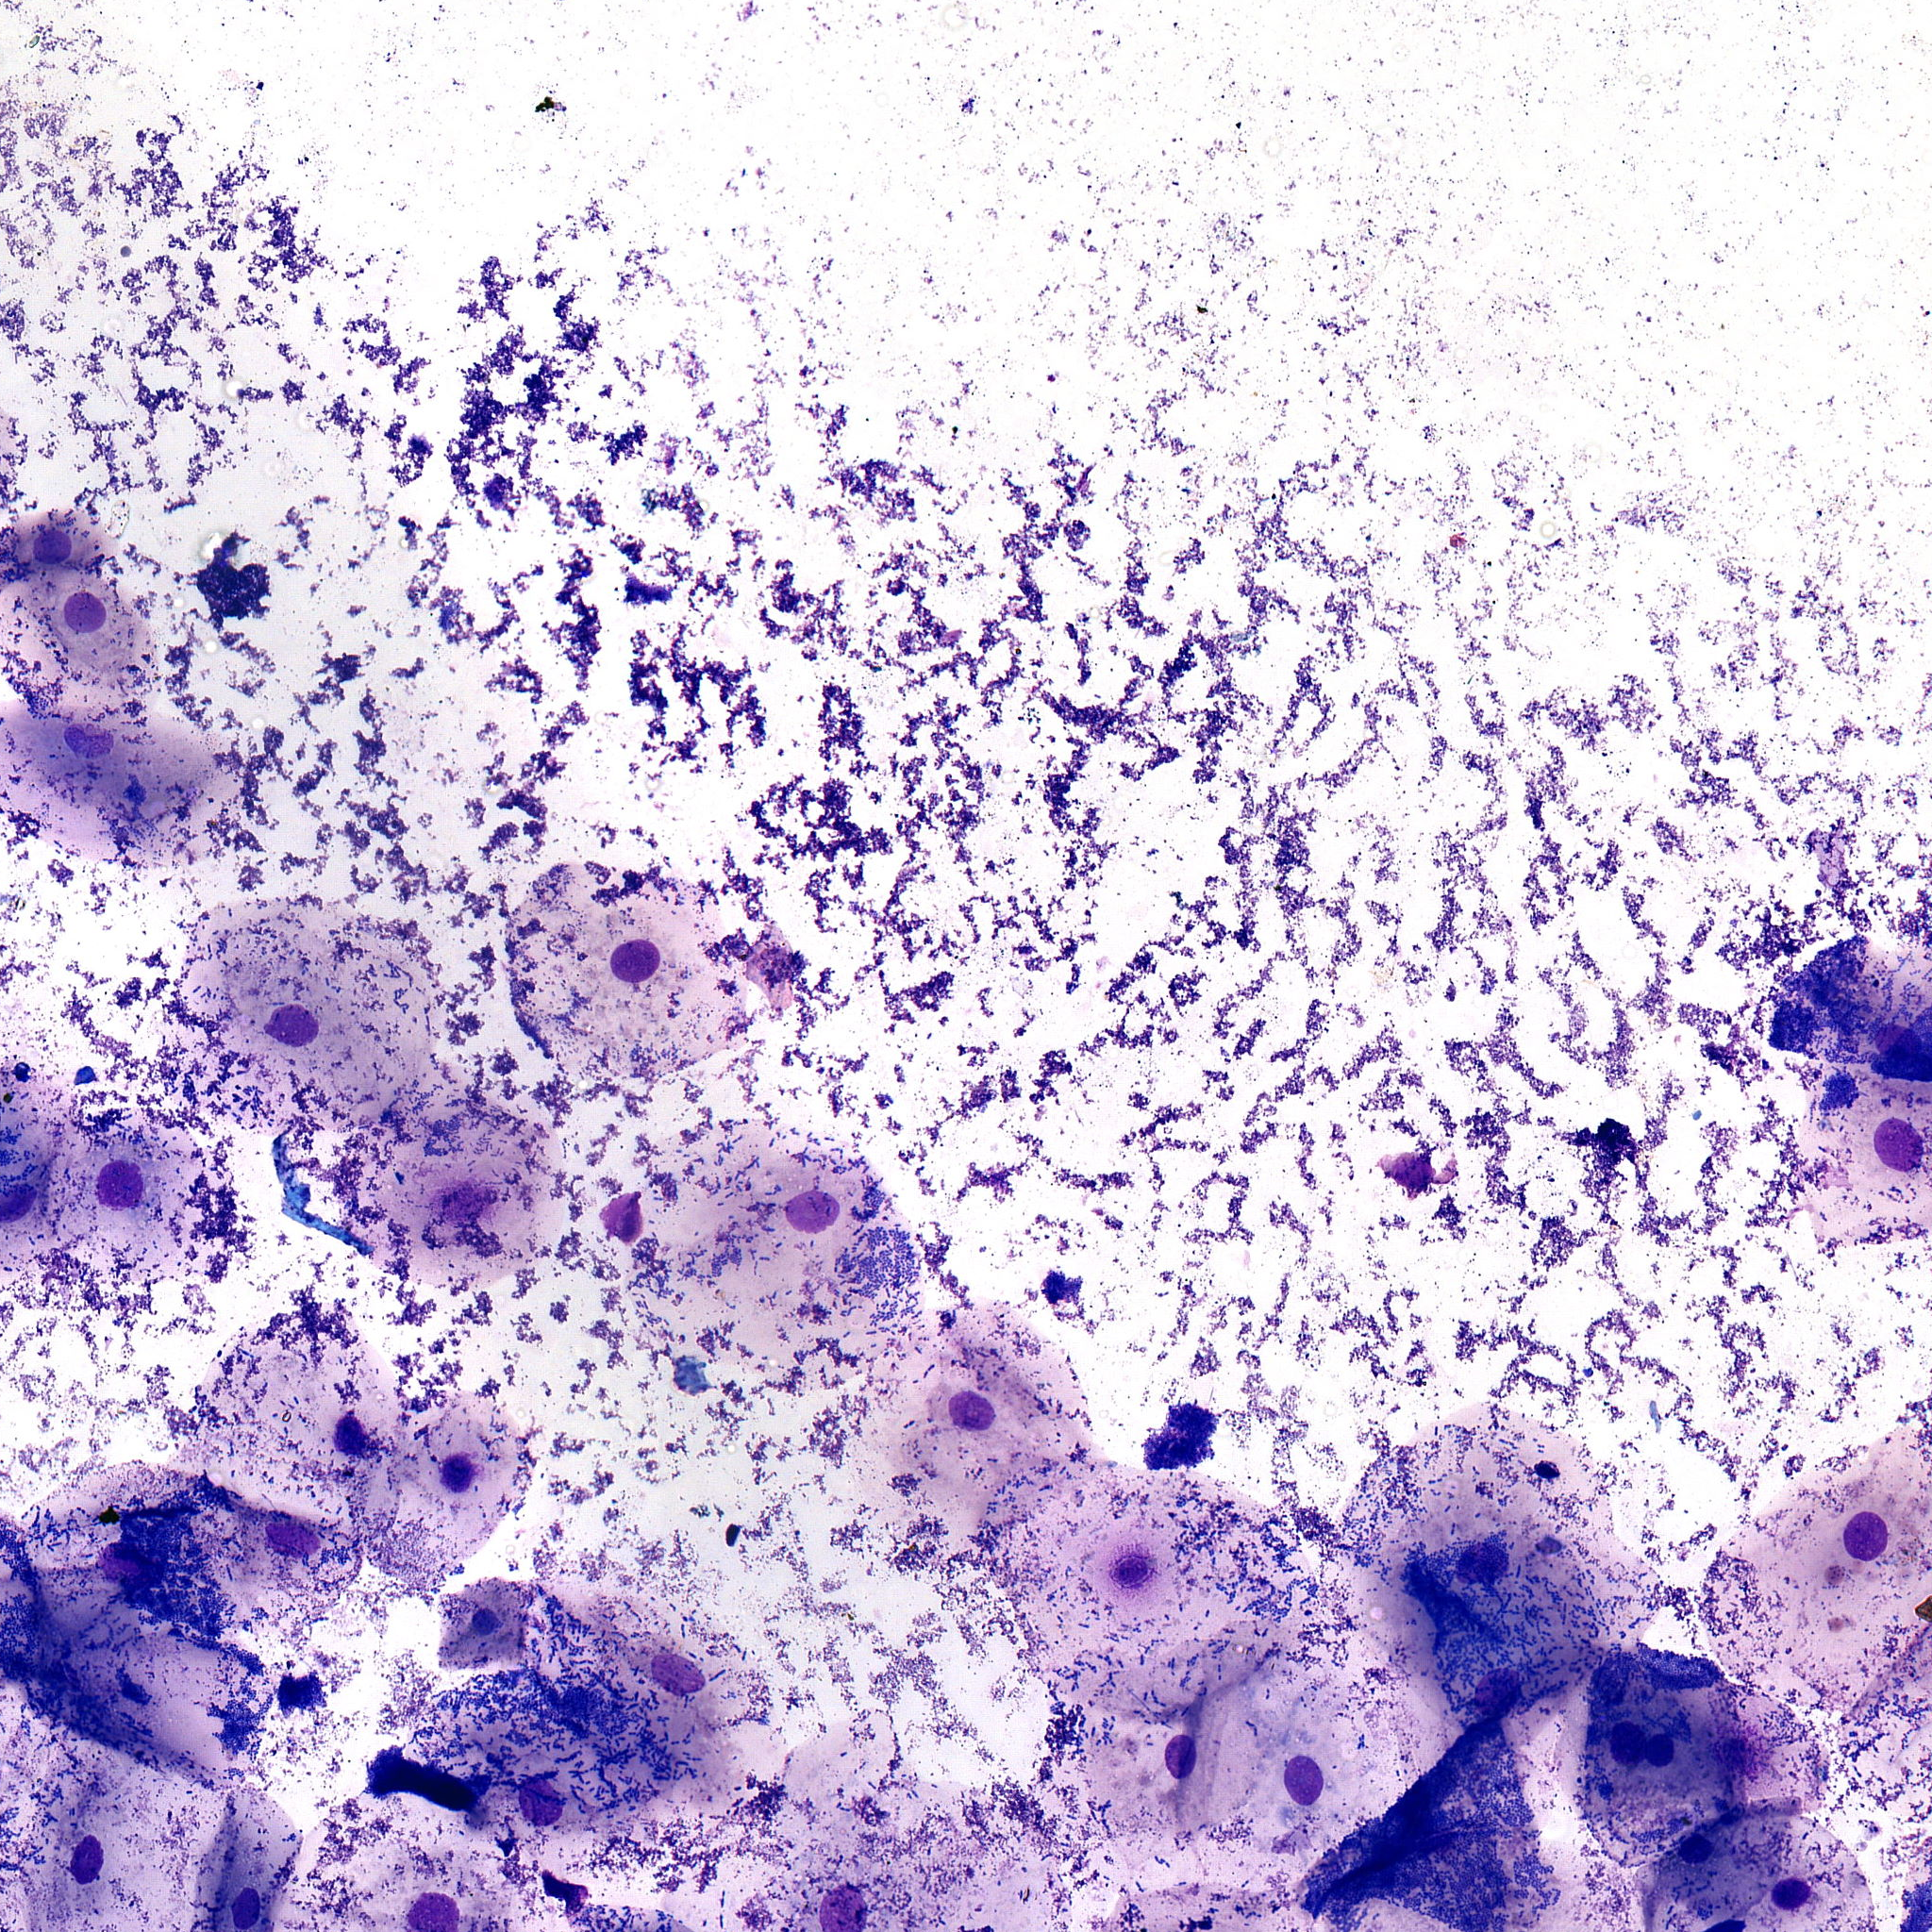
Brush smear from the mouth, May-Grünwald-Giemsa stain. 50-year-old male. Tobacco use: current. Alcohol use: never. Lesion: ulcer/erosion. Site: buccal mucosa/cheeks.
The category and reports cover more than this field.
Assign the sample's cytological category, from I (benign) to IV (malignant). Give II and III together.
Category I: benign squamous cells without atypia.
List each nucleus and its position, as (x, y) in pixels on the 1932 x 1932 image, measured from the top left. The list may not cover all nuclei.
Nuclei: (53, 546); (86, 613); (91, 743); (636, 960); (293, 1025); (1899, 1145); (121, 1185); (466, 1200); (813, 1212); (970, 1410); (458, 1474); (1866, 1536); (292, 1538); (118, 1560); (1483, 1563); (1130, 1570); (486, 1623); (677, 1674); (1497, 1693); (1629, 1743); (1660, 1750); (1181, 1757); (1304, 1781); (540, 1802); (1697, 1849); (87, 1859); (1791, 1895); (842, 1907); (246, 1909); (433, 1912)
Patient's initial cytology report: Normal.
Review of this slide: NILM.